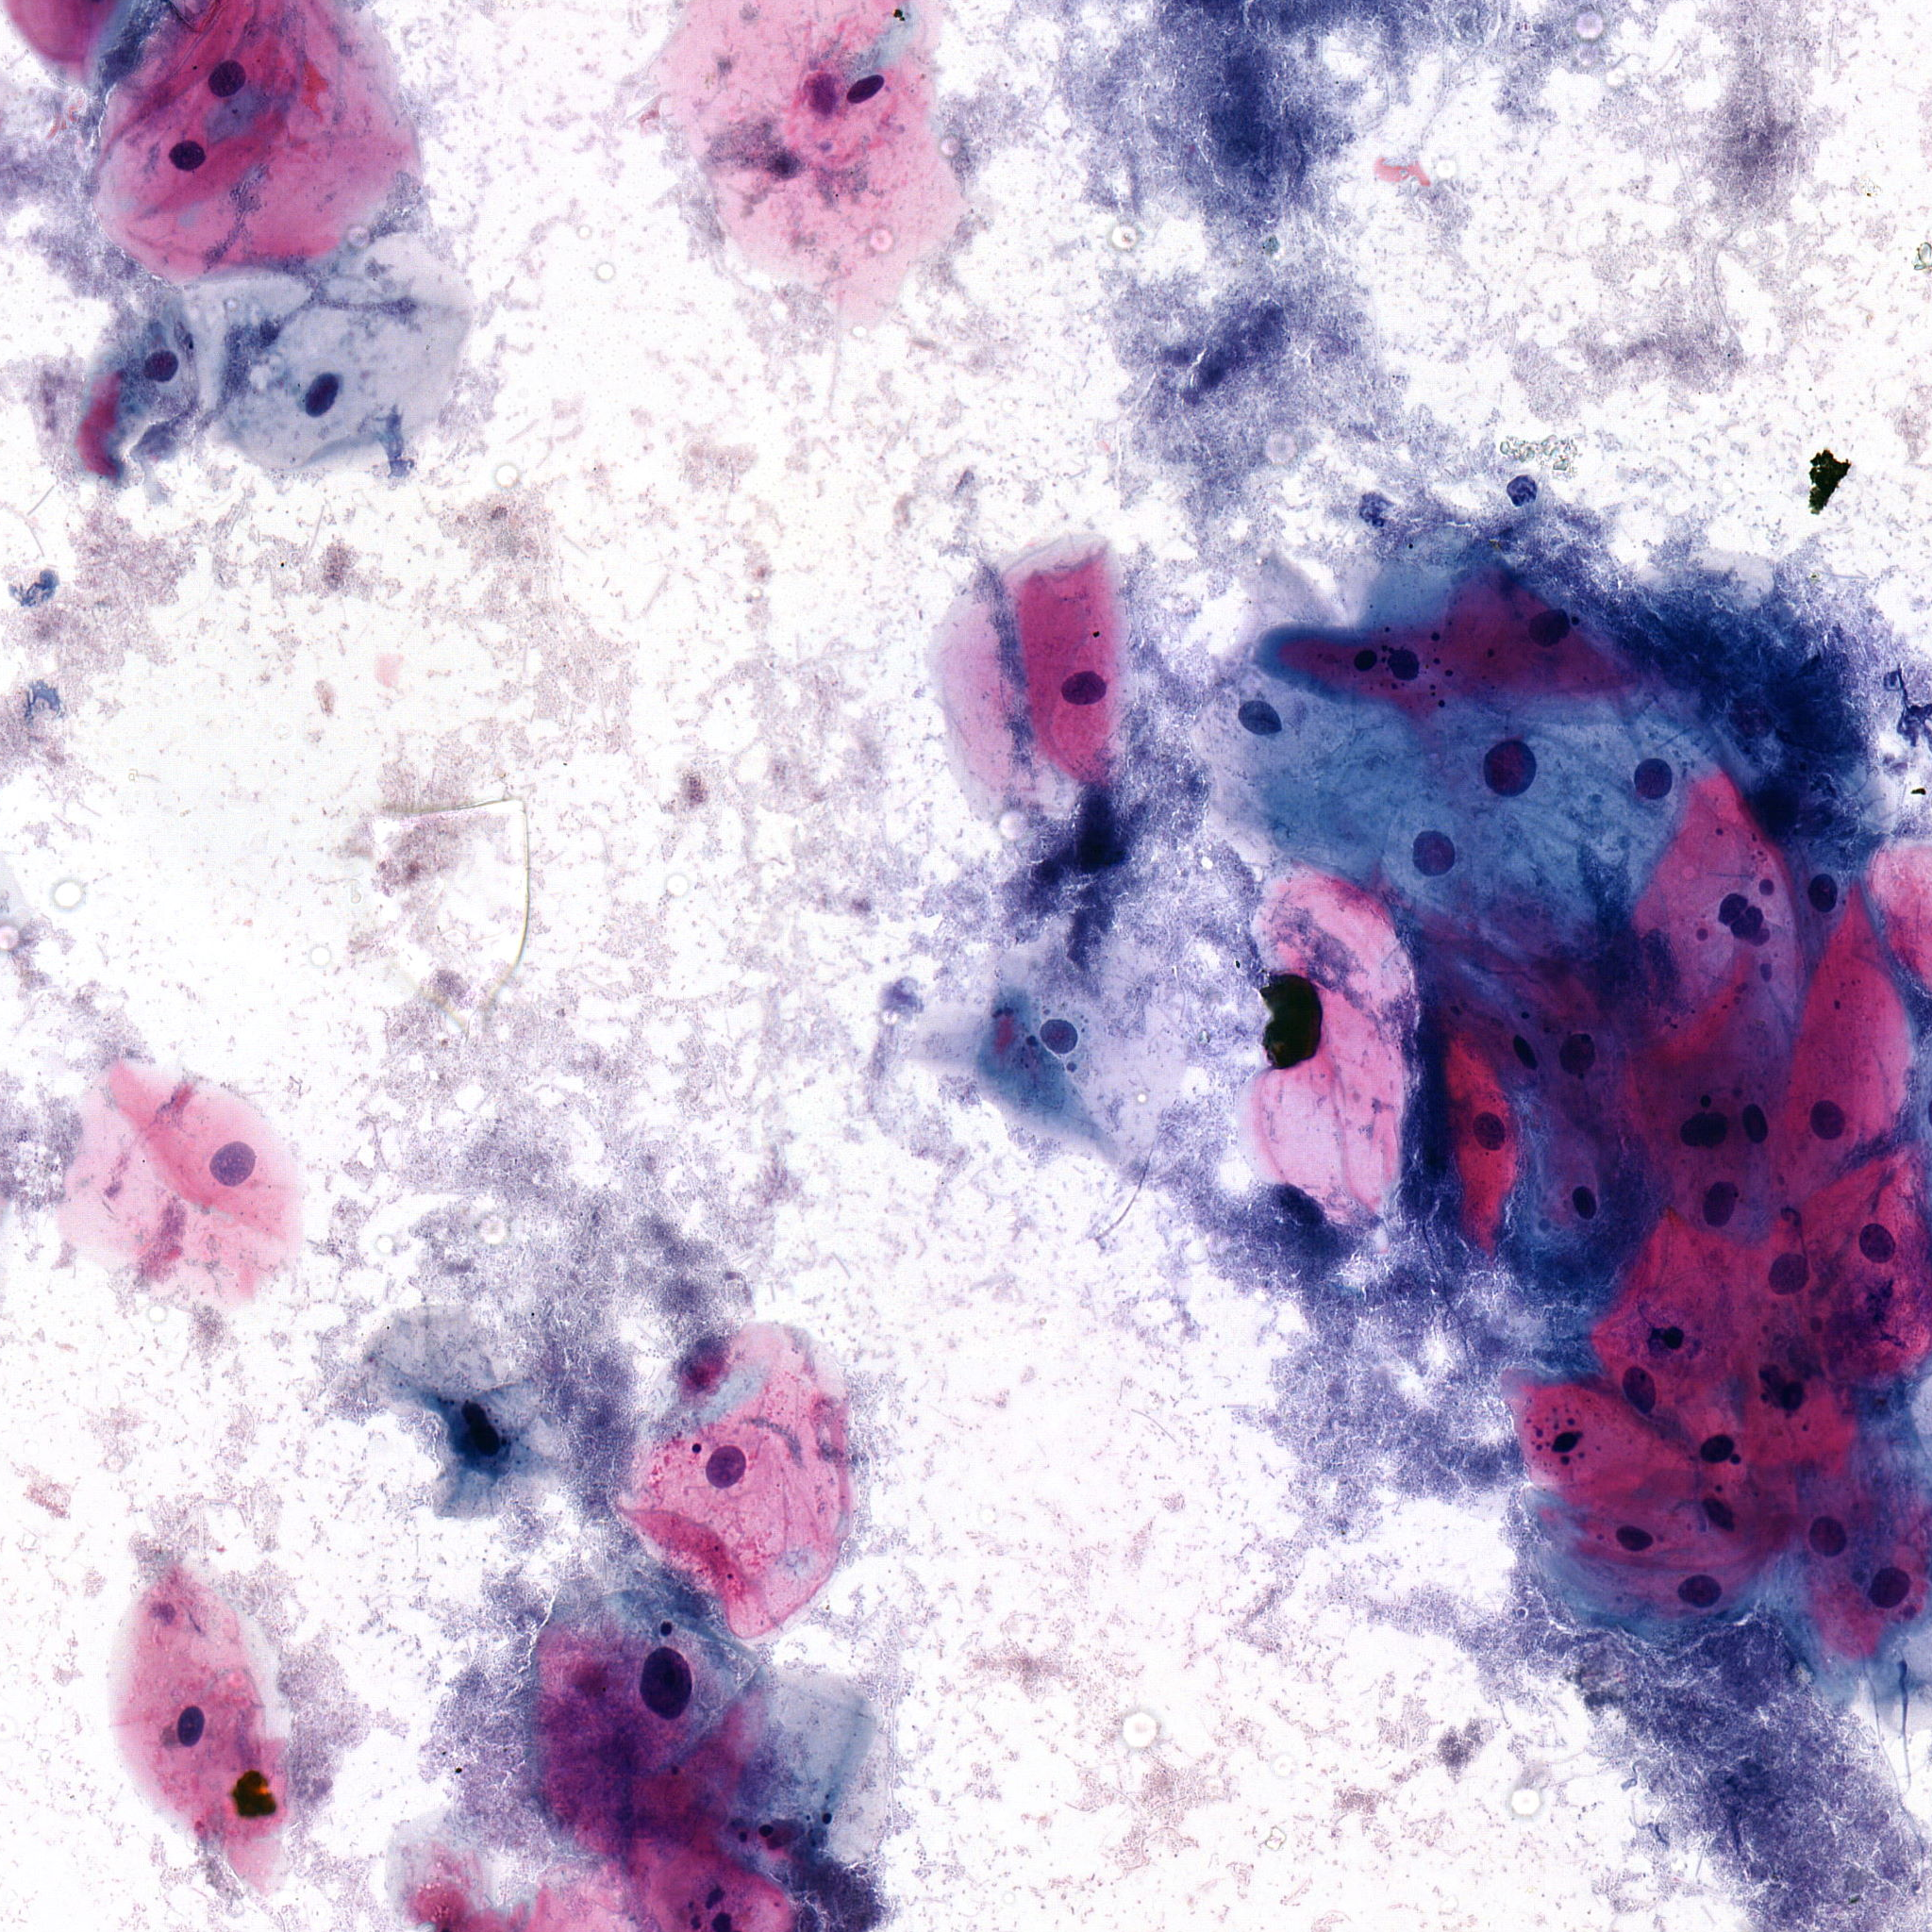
Cells brushed from the oral mucosa, Papanicolaou stain.
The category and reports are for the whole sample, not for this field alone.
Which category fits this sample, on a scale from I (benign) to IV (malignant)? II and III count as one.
Category II or III: mild changes up to atypical or suspicious cells, not definitely malignant.
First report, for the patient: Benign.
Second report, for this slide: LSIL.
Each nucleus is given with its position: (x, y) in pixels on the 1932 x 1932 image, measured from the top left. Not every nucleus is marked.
Nuclei: (227, 79); (865, 89); (820, 93); (187, 156); (161, 366); (322, 395); (1549, 627); (1404, 665); (1083, 687); (1259, 717); (1510, 767); (1653, 779); (1433, 853); (1823, 893); (1059, 1036); (1577, 1053); (1828, 1118); (1755, 1123); (1704, 1129); (1489, 1131); (233, 1163); (1584, 1203); (1720, 1204); (1876, 1243); (1788, 1274); (1781, 1387); (1638, 1391); (1566, 1442); (1717, 1449); (726, 1467); (1719, 1514); (1828, 1537); (1634, 1538); (1890, 1588); (1699, 1591); (666, 1684); (191, 1726)